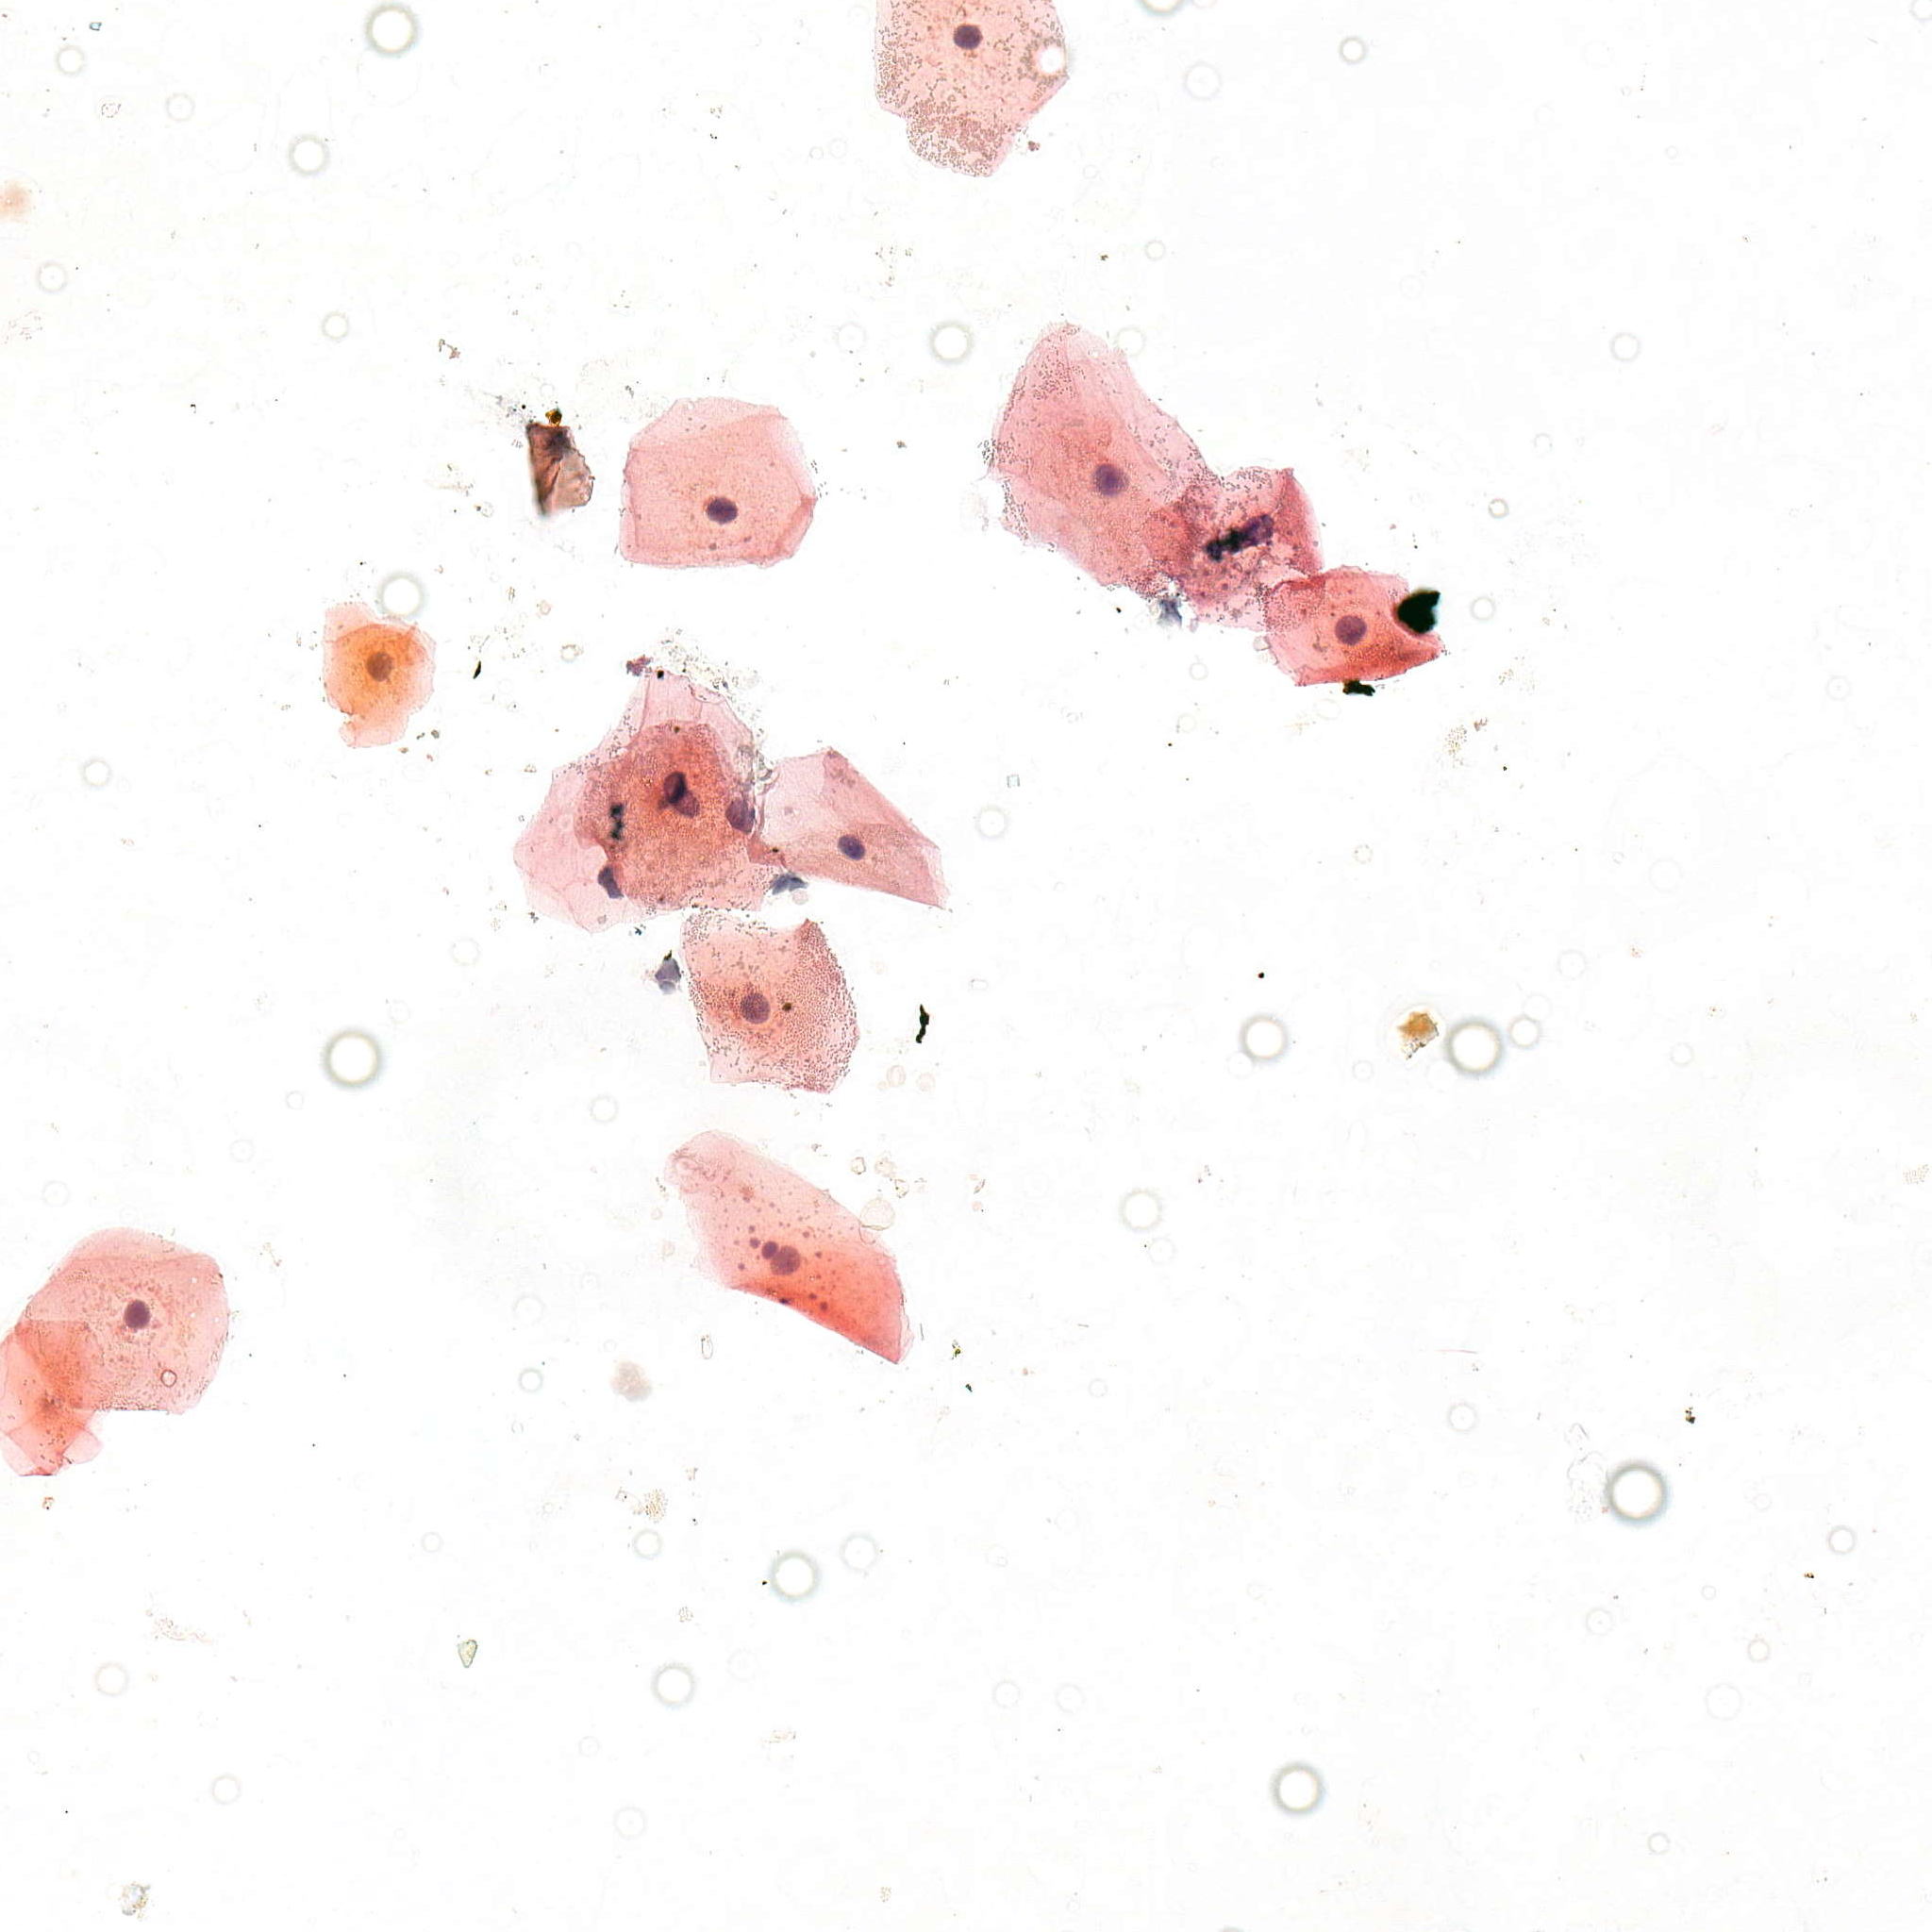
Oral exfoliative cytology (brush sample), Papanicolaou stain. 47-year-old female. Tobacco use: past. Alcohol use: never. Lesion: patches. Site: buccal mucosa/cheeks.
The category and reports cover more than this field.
The sample was graded category I on a scale from I to IV: benign squamous cells without atypia.
Original report on the patient: Benign oral lesion.
Later read of this slide: NILM.
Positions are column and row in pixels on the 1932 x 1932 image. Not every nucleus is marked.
Nuclei: column 967, row 36; column 1110, row 476; column 720, row 508; column 1256, row 531; column 1351, row 630; column 379, row 665; column 676, row 786; column 688, row 804; column 740, row 816; column 852, row 847; column 756, row 1007; column 785, row 1261; column 136, row 1316